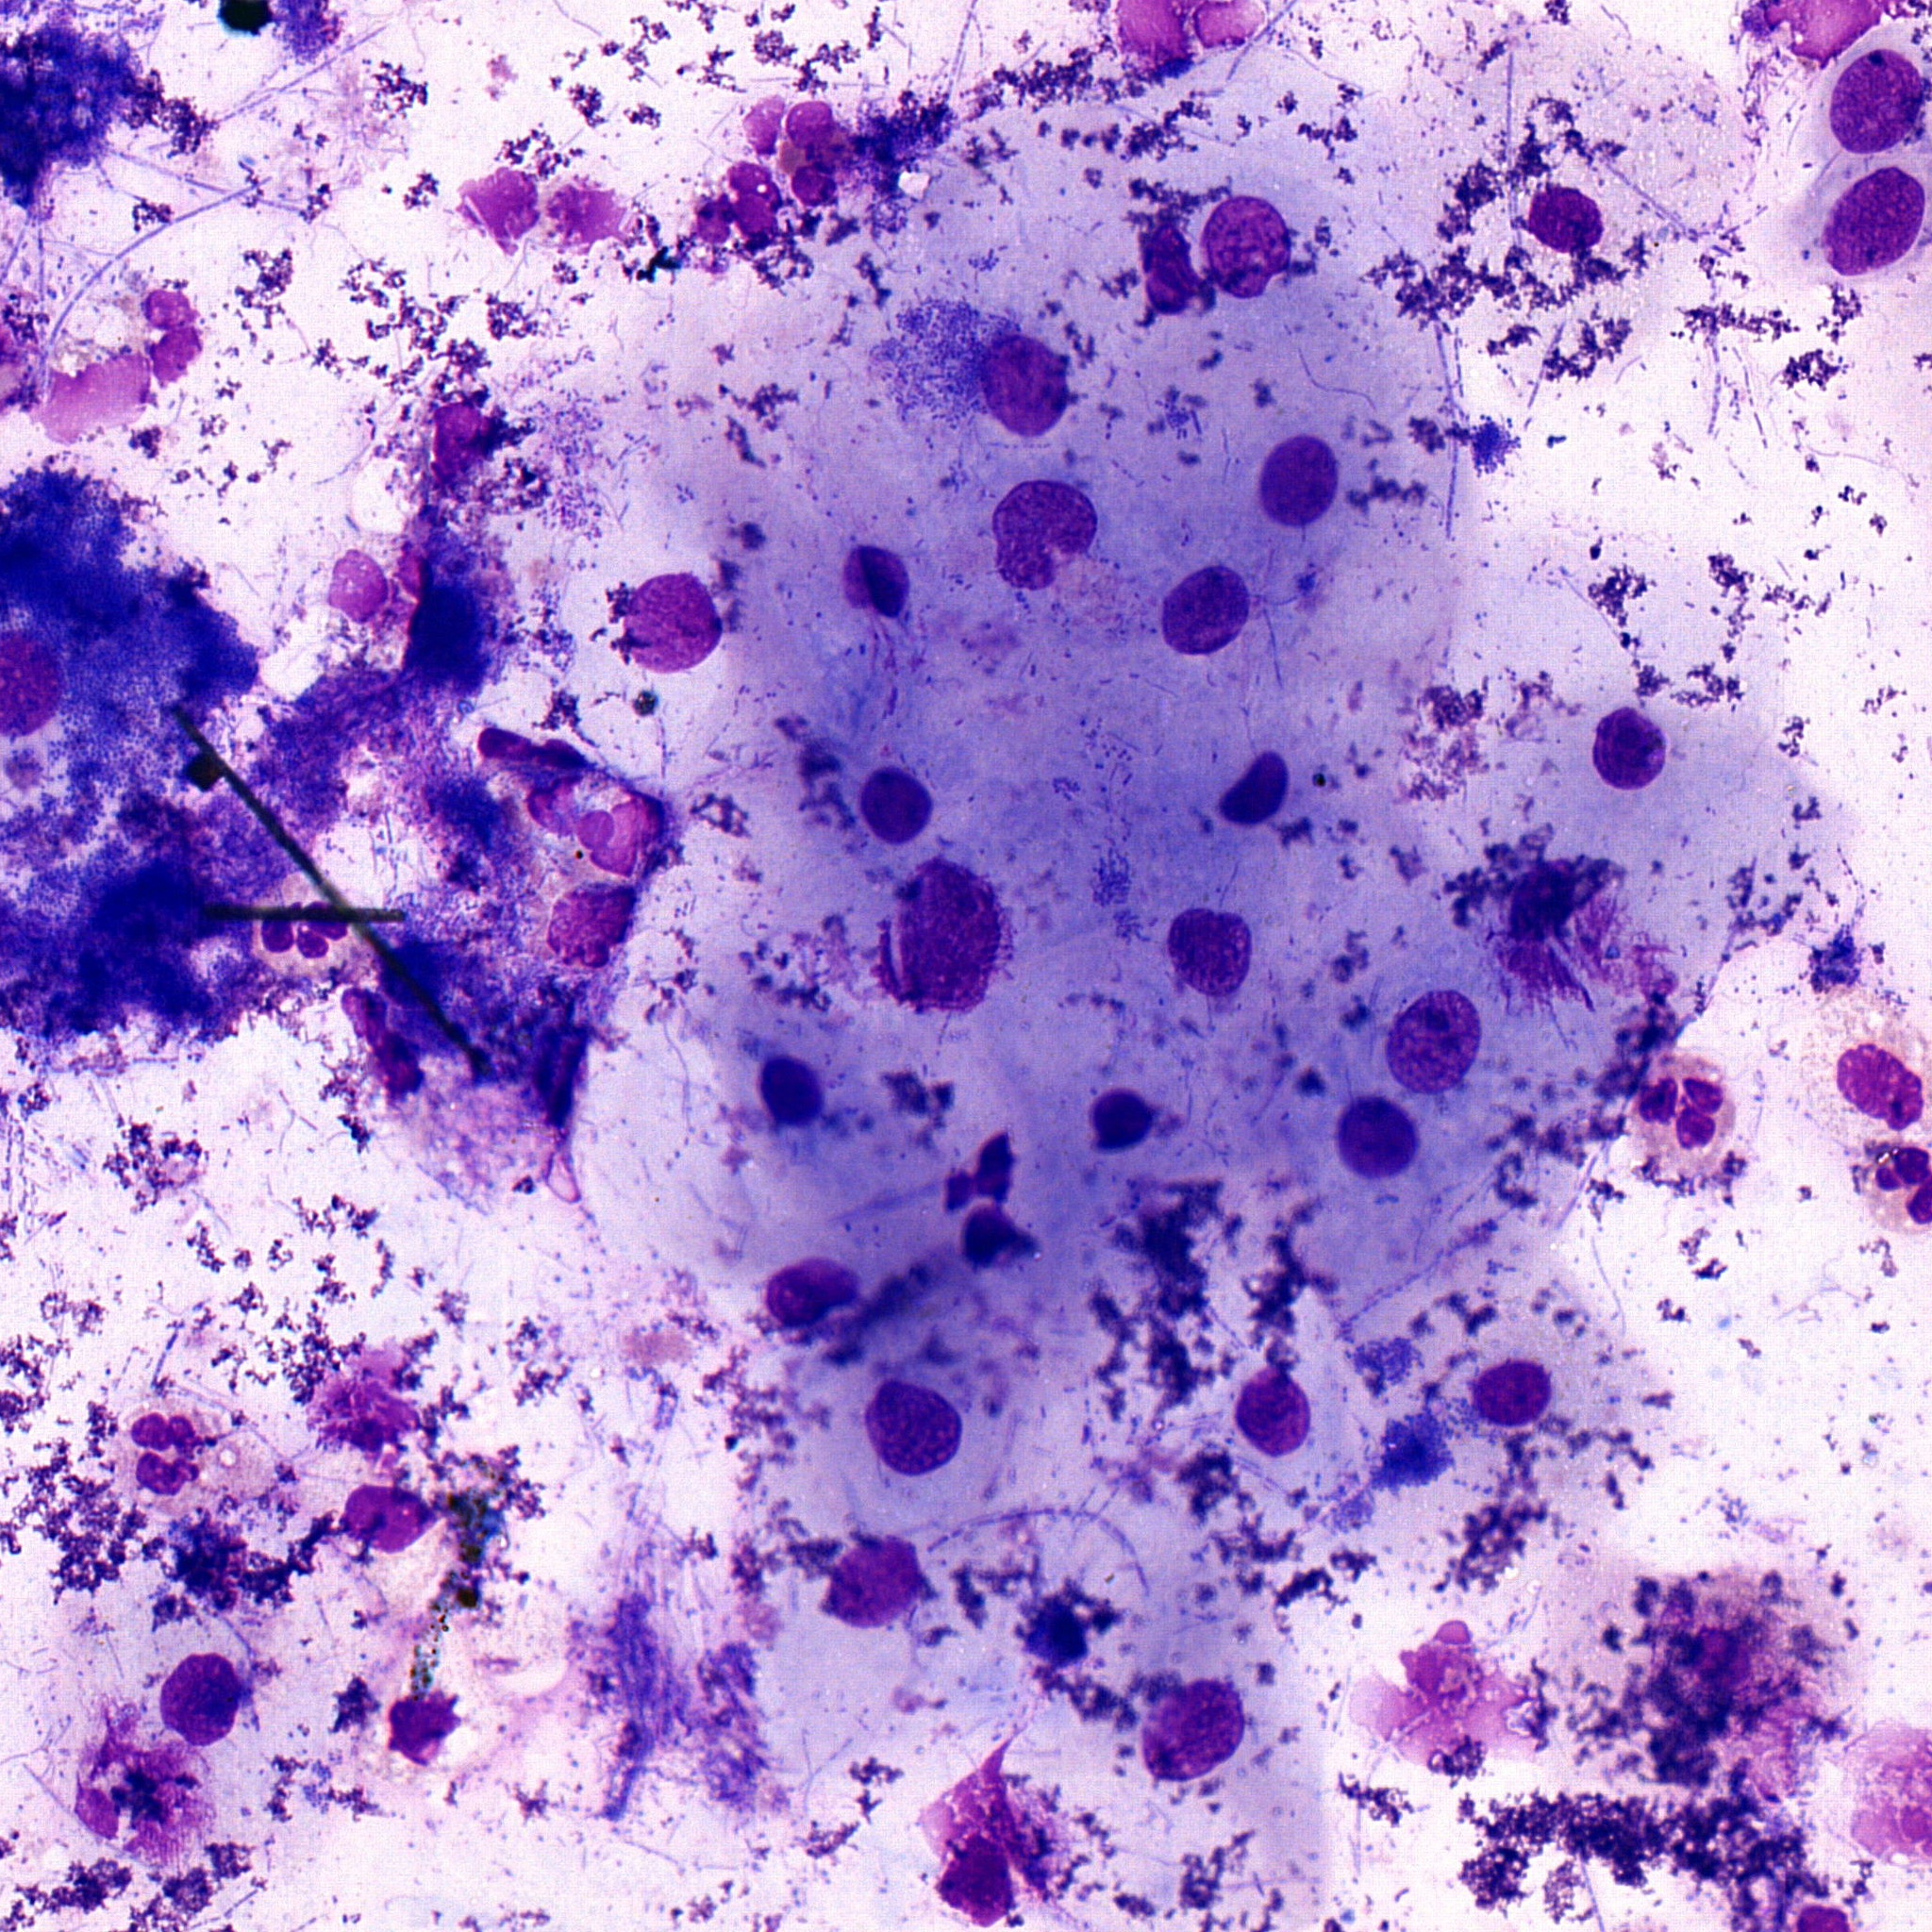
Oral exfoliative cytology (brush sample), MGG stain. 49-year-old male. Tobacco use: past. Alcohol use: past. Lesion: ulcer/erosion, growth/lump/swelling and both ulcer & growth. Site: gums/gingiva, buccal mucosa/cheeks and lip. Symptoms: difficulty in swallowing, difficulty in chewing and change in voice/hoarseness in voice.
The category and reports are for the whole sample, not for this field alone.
Sample category I (scale I to IV): normal or benign squamous epithelial cells, no cytological atypia.
Patient's initial cytology report: Normal.
Review of this slide: Normal.
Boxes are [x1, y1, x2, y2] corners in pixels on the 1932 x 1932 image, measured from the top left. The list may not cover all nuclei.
Nuclei: [1830, 51, 1931, 152]; [1824, 169, 1922, 272]; [1203, 196, 1292, 298]; [983, 338, 1068, 435]; [1258, 435, 1338, 528]; [992, 484, 1096, 586]; [842, 545, 909, 617]; [1160, 565, 1250, 654]; [1592, 707, 1665, 789]; [1217, 751, 1289, 824]; [858, 766, 932, 844]; [1171, 910, 1251, 995]; [1390, 991, 1478, 1091]; [758, 1055, 823, 1127]; [1090, 1088, 1157, 1150]; [1336, 1095, 1417, 1178]; [764, 1257, 858, 1326]; [1470, 1358, 1551, 1426]; [1234, 1364, 1309, 1456]; [864, 1380, 961, 1474]; [831, 1534, 920, 1622]; [160, 1653, 242, 1744]; [1138, 1679, 1248, 1775]